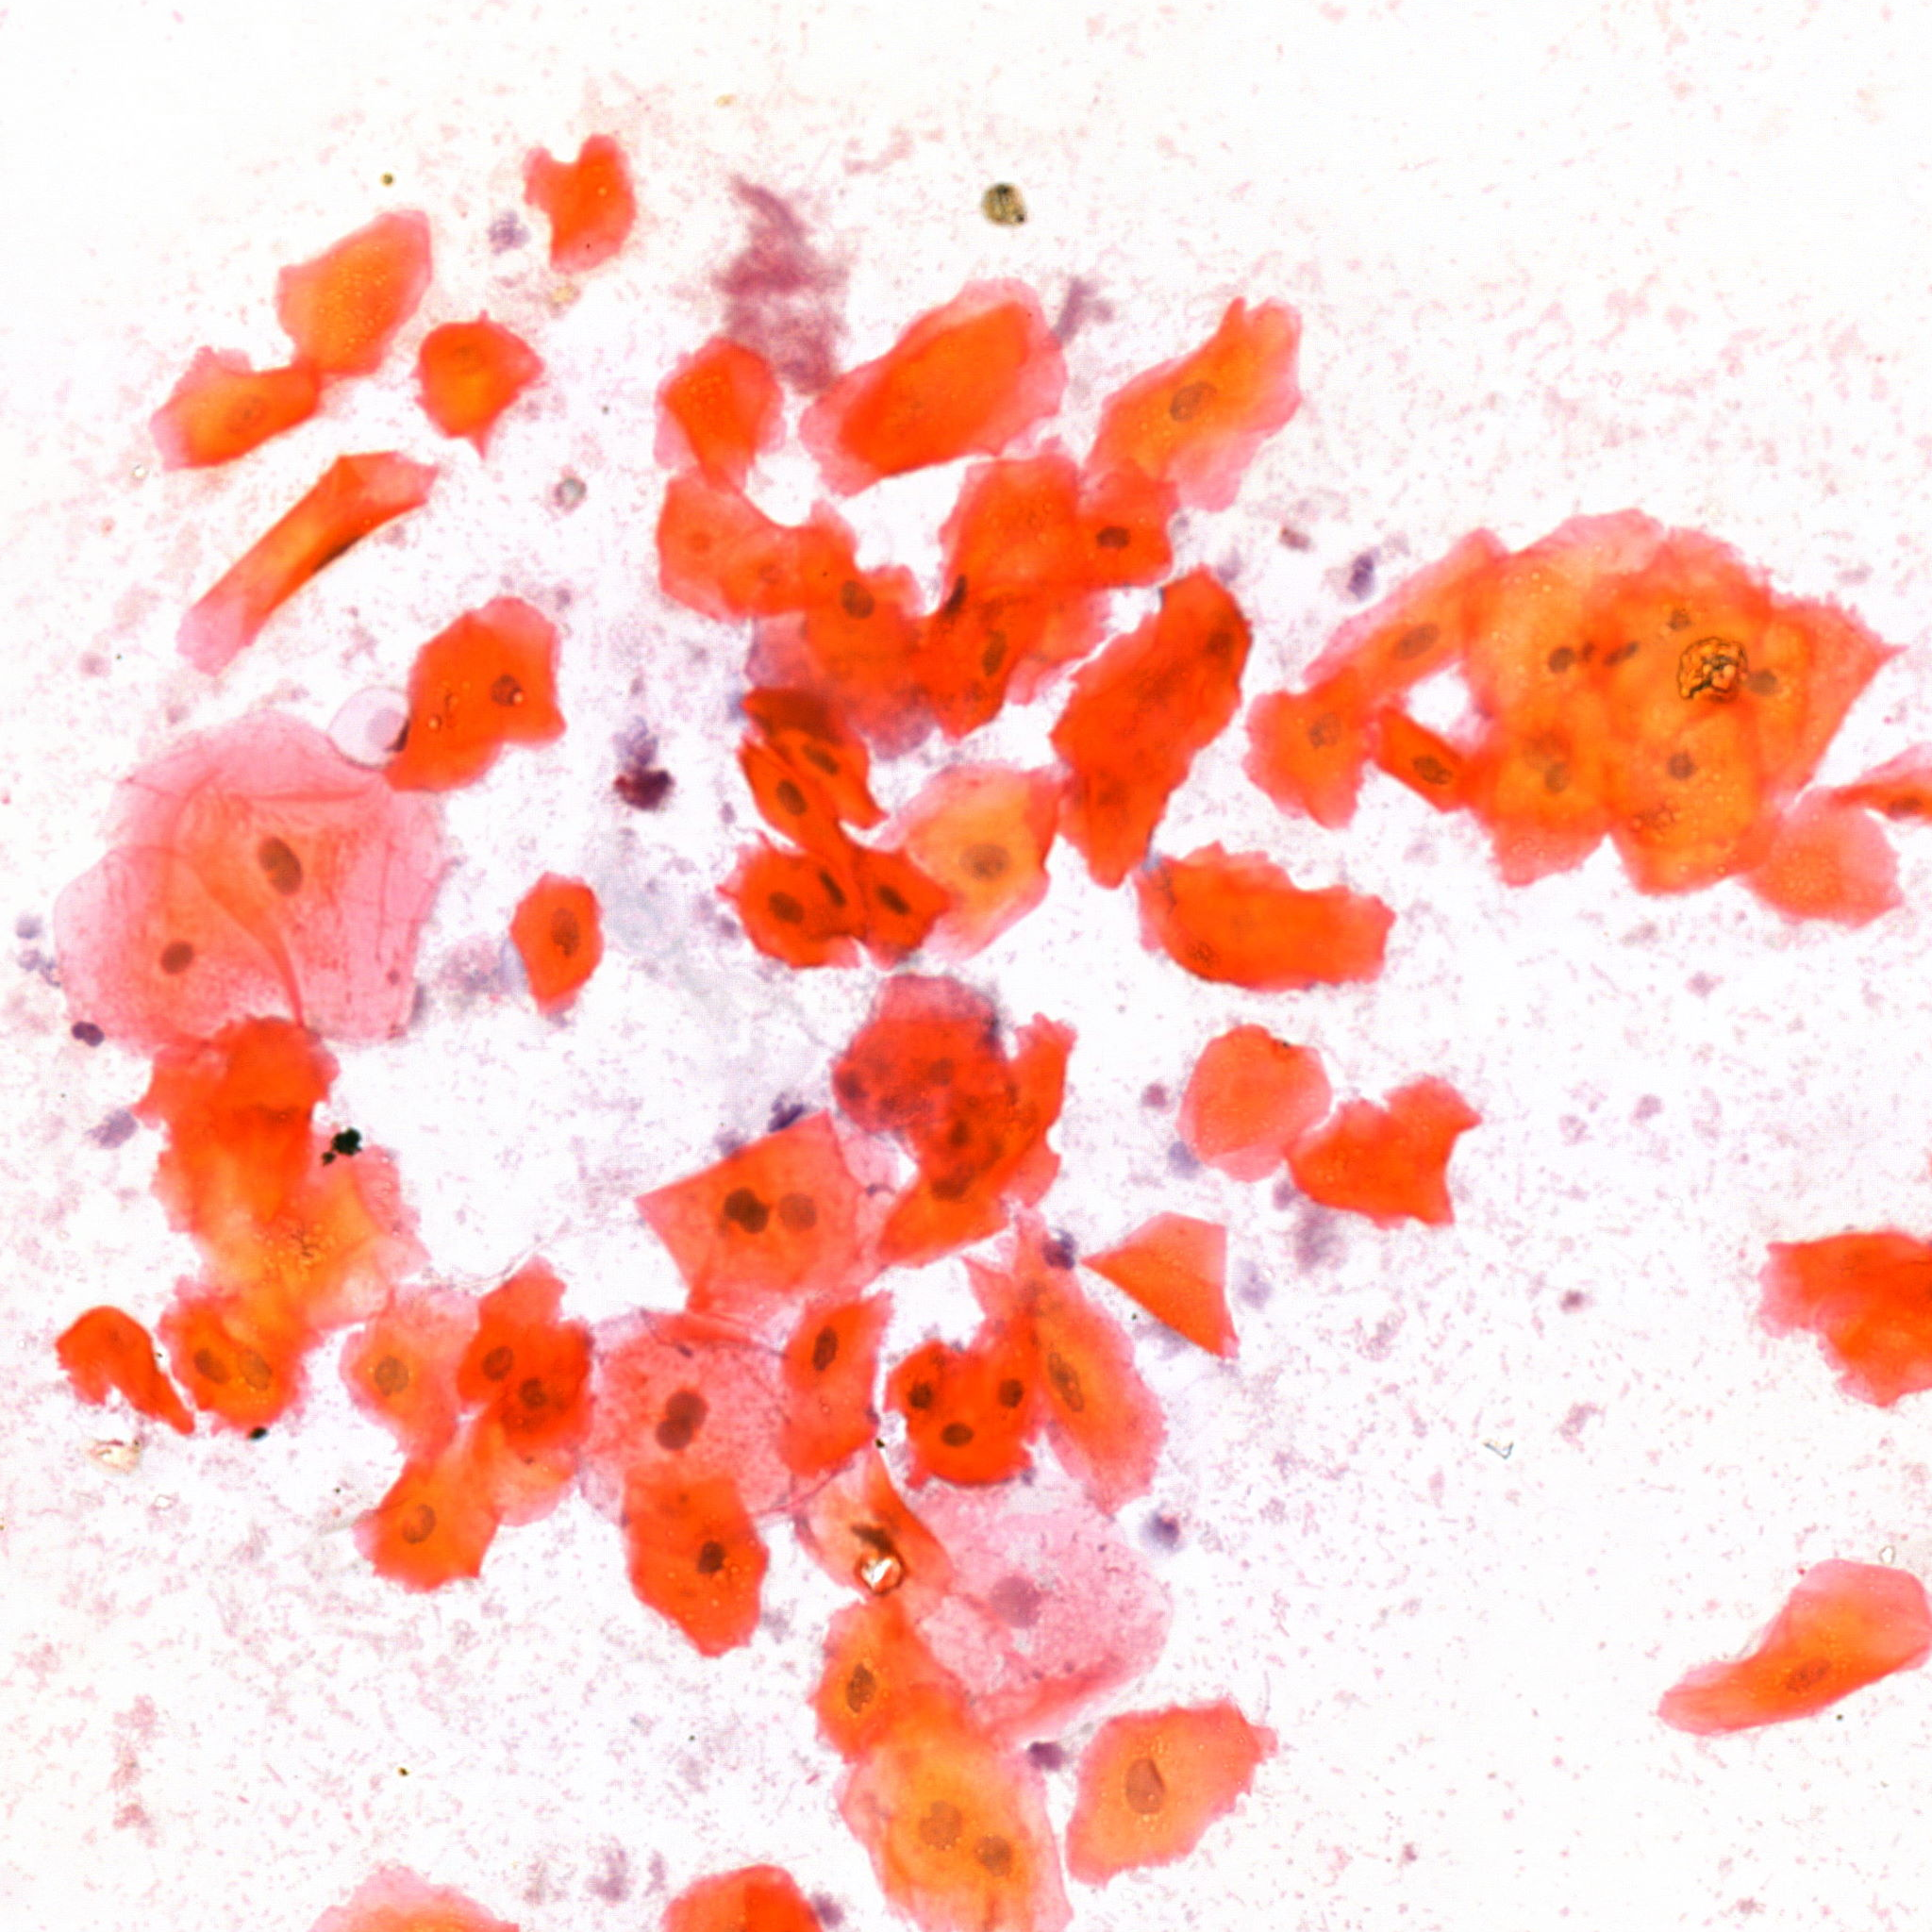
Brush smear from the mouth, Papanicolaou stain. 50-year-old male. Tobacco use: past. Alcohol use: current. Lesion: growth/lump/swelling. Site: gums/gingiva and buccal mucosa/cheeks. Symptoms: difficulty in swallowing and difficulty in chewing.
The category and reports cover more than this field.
Sample category I (scale I to IV): normal or benign squamous epithelial cells, no cytological atypia.
Original report on the patient: Focal dense lymphocytic infiltrate with fibrosis.
Later read of this slide: Normal, uneven smear.
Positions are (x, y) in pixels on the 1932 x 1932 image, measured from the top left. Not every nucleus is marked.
Nuclei: (1194, 402); (1114, 538); (699, 544); (858, 600); (1416, 642); (994, 653); (1562, 658); (1763, 683); (509, 690); (1324, 730); (1682, 765); (1432, 770); (1557, 779); (791, 796); (983, 864); (281, 866); (892, 900); (786, 907); (564, 932); (1202, 953); (176, 960); (941, 1072); (267, 1120); (952, 1183); (741, 1204); (798, 1211); (757, 1217); (825, 1349); (498, 1364); (211, 1367); (254, 1370); (392, 1376); (1066, 1382); (534, 1393); (1009, 1394); (920, 1397); (684, 1422); (958, 1434); (418, 1524); (711, 1557); (1017, 1602); (1808, 1674); (861, 1689); (1145, 1785); (942, 1824); (993, 1854)